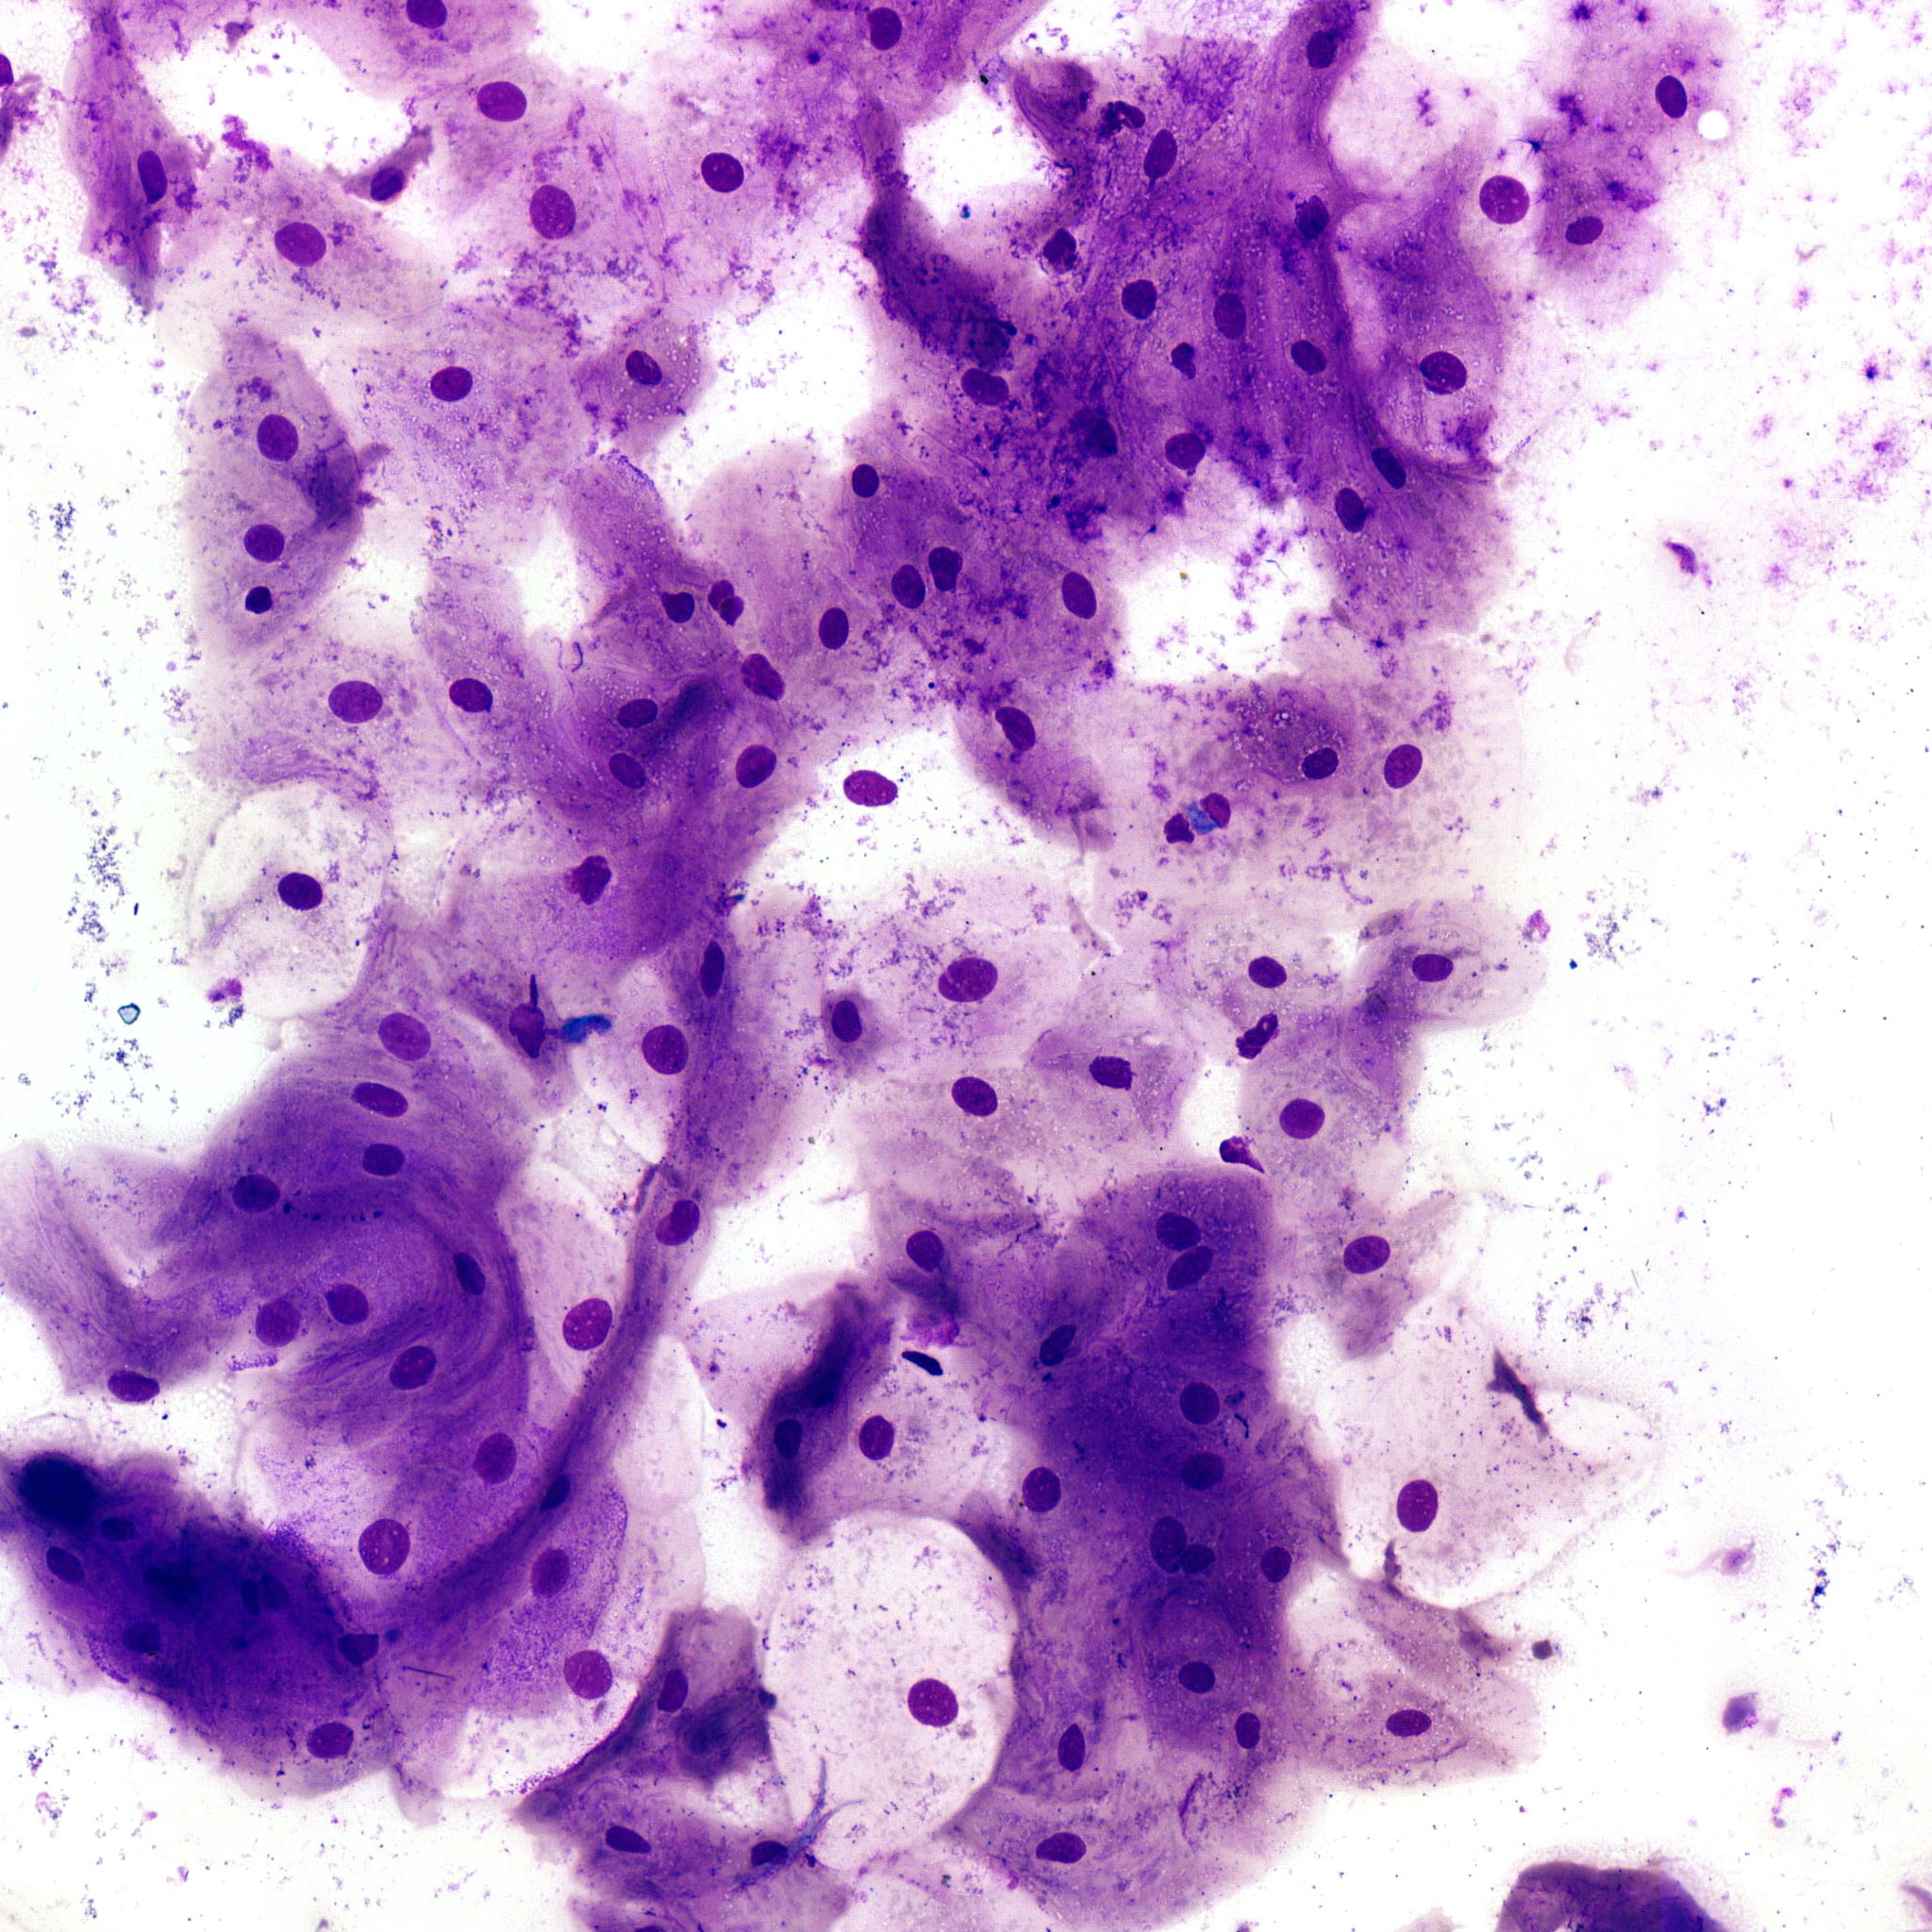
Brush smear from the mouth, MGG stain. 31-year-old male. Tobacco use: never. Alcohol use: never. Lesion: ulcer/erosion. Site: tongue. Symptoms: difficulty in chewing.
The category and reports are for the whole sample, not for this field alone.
Cytological category of the sample: I of IV, benign squamous cells without atypia.
Patient's initial cytology report: Normal.
Review of this slide: NILM.
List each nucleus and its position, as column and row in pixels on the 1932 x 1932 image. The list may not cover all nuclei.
Nuclei: column 426, row 14; column 884, row 27; column 1322, row 48; column 1671, row 96; column 501, row 101; column 1159, row 154; column 721, row 172; column 151, row 176; column 1504, row 199; column 552, row 211; column 1311, row 217; column 1583, row 230; column 300, row 243; column 1059, row 249; column 1138, row 299; column 1229, row 316; column 1307, row 356; column 1183, row 360; column 643, row 367; column 1442, row 372; column 450, row 383; column 984, row 386; column 1090, row 433; column 277, row 437; column 1185, row 450; column 1388, row 467; column 865, row 481; column 1351, row 509; column 263, row 542; column 944, row 569; column 908, row 585; column 1078, row 594; column 677, row 607; column 833, row 628; column 762, row 676; column 470, row 695; column 355, row 701; column 636, row 713; column 1015, row 728; column 1319, row 763; column 755, row 766; column 1402, row 766; column 627, row 770; column 588, row 879; column 299, row 891; column 1432, row 967; column 711, row 968; column 1266, row 972; column 966, row 977; column 845, row 1019; column 404, row 1036; column 664, row 1049; column 1110, row 1073; column 973, row 1095; column 378, row 1099; column 1301, row 1118; column 382, row 1158; column 255, row 1192; column 677, row 1220; column 1178, row 1231; column 924, row 1249; column 1366, row 1254; column 1190, row 1267; column 468, row 1273; column 346, row 1303; column 277, row 1320; column 586, row 1324; column 1056, row 1345; column 411, row 1367; column 133, row 1387; column 1199, row 1402; column 787, row 1437; column 876, row 1438; column 494, row 1458; column 1200, row 1471; column 1040, row 1489; column 1417, row 1506; column 1181, row 1545; column 383, row 1547; column 1275, row 1563; column 65, row 1566; column 550, row 1572; column 142, row 1638; column 586, row 1674; column 1195, row 1677; column 672, row 1690; column 932, row 1702; column 1407, row 1722; column 1247, row 1729; column 329, row 1738; column 1070, row 1747; column 628, row 1839; column 1059, row 1847; column 769, row 1853